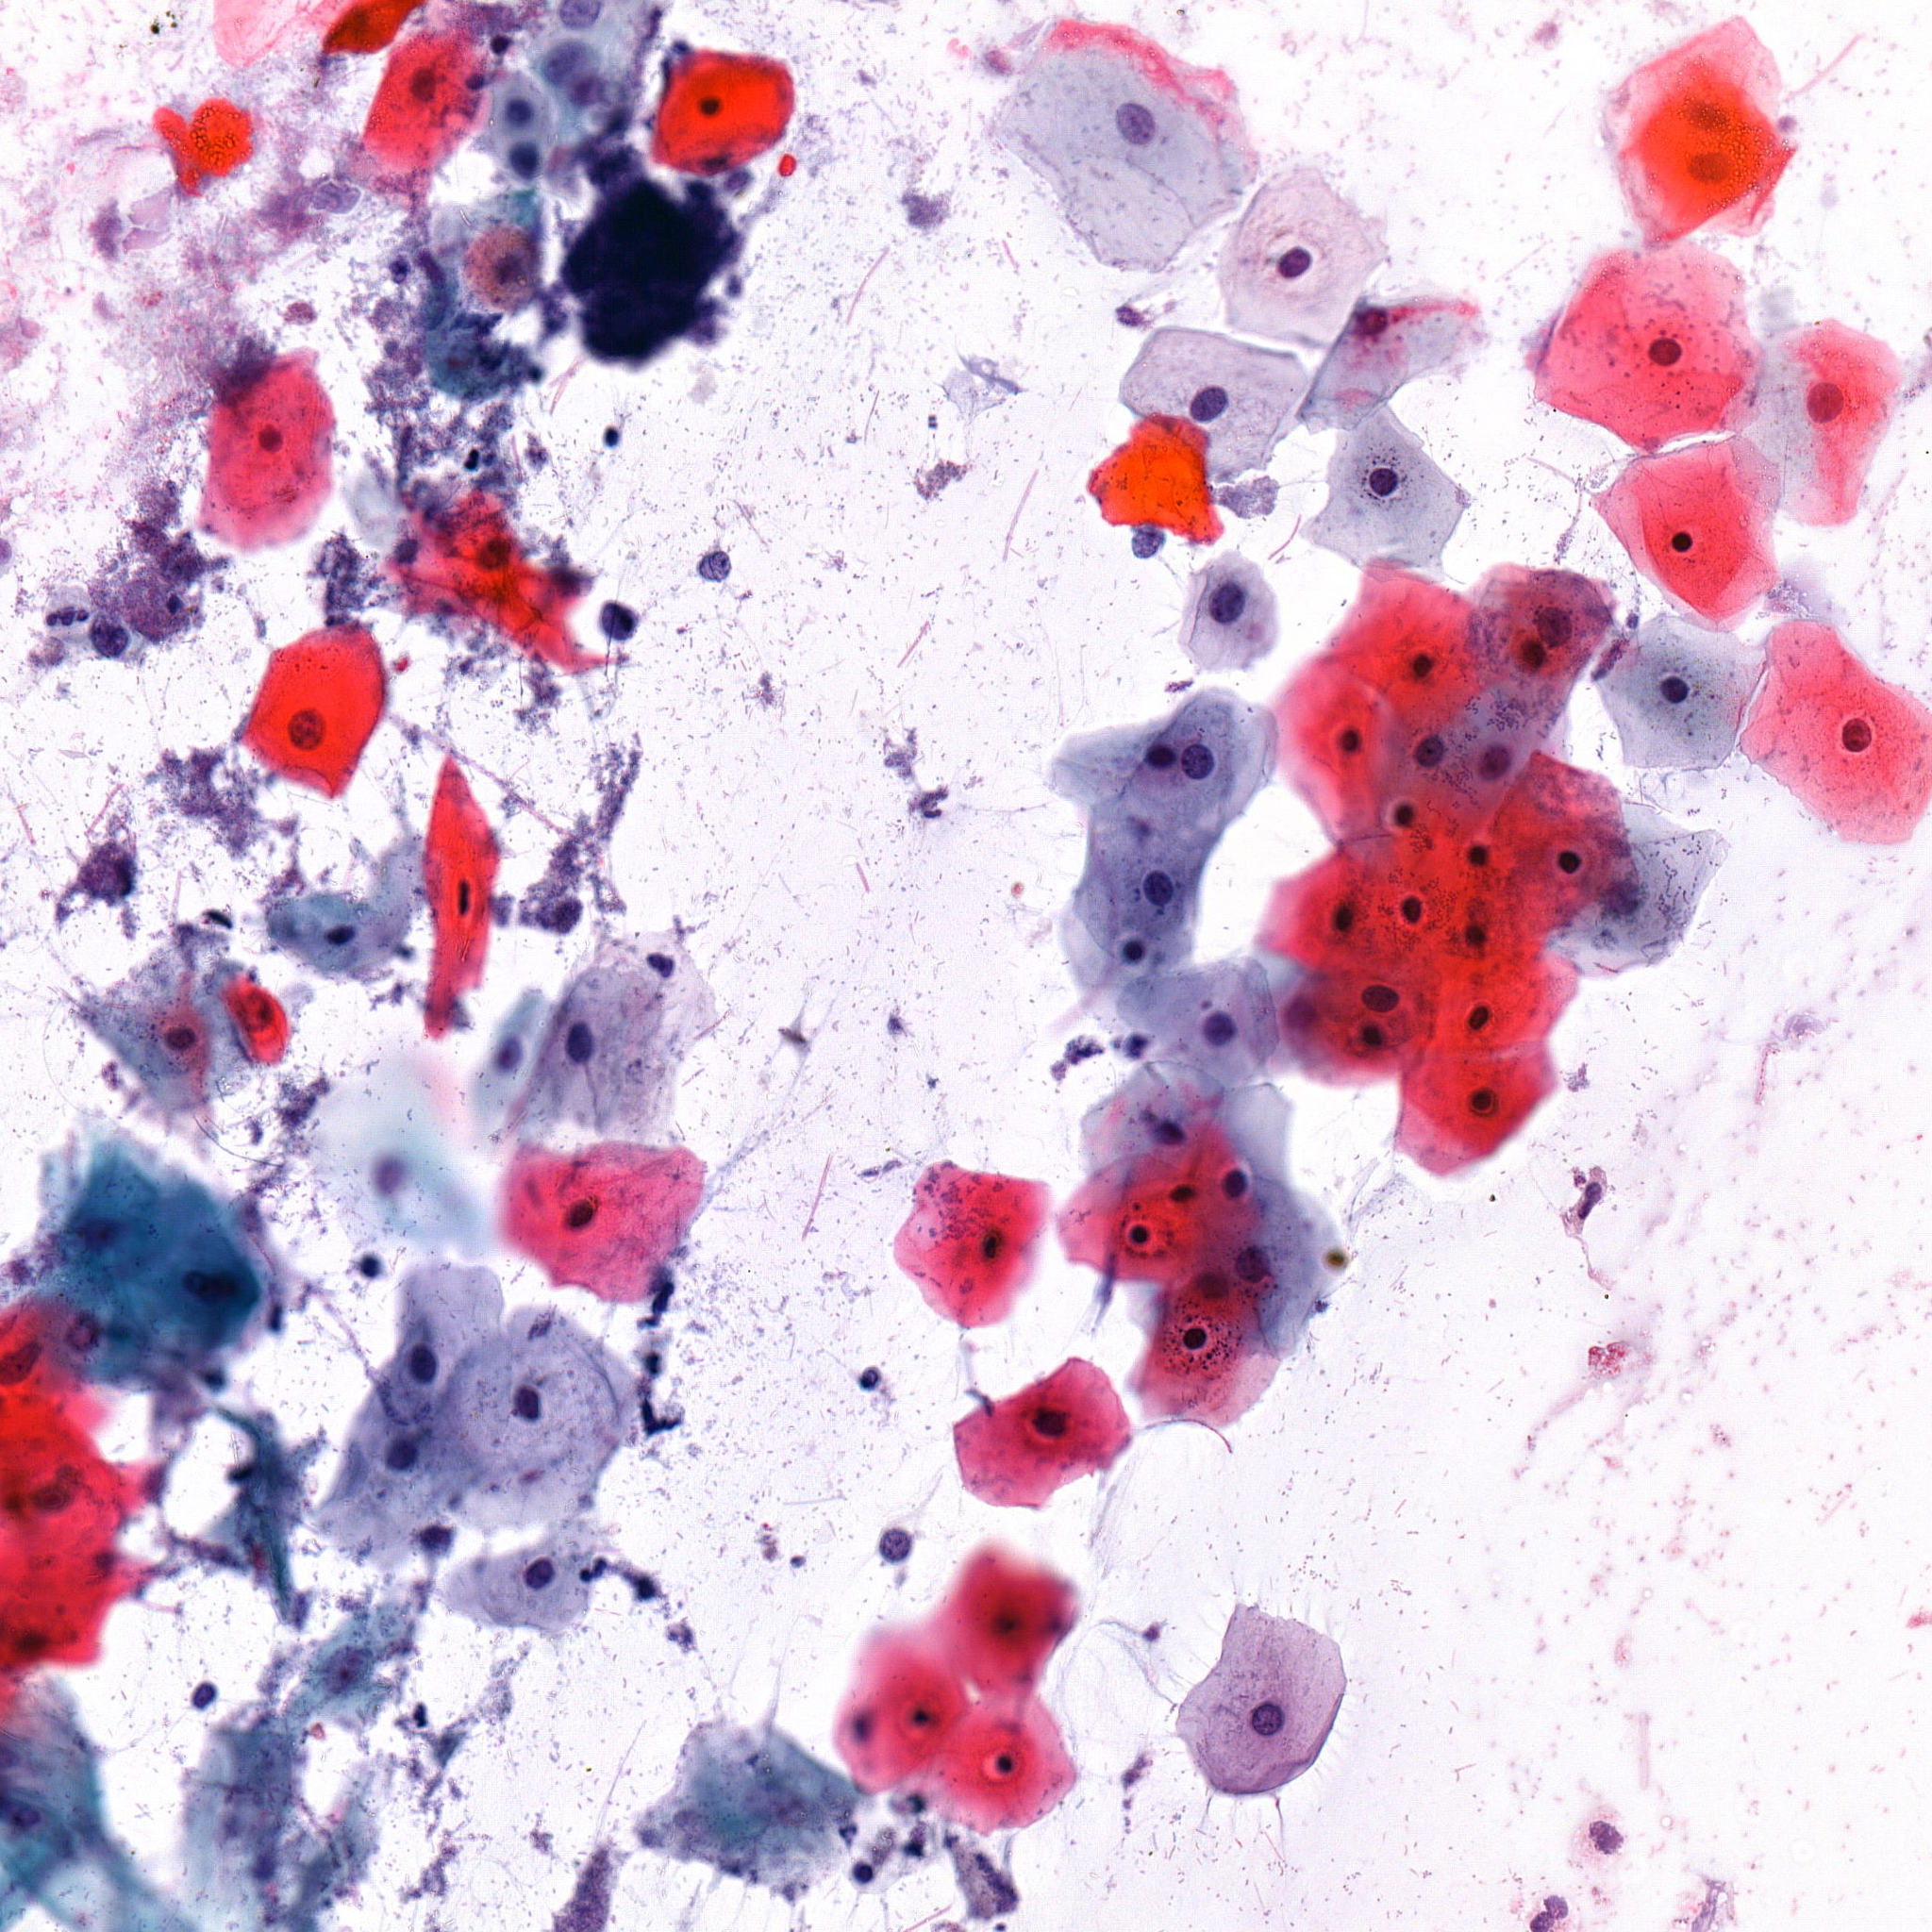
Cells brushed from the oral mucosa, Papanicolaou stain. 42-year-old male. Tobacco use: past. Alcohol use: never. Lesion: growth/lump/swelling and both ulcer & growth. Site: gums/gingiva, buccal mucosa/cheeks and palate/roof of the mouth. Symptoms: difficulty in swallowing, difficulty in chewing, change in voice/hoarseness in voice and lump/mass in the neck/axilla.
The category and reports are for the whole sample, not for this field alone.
The sample was graded category II or III on a scale from I to IV: mild changes up to atypical or suspicious cells, not definitely malignant.
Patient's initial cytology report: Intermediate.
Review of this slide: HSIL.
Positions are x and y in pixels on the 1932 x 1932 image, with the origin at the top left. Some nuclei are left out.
Nuclei: x=423, y=84; x=709, y=107; x=517, y=111; x=1708, y=115; x=1135, y=125; x=1710, y=167; x=1293, y=263; x=1666, y=352; x=1825, y=404; x=1208, y=405; x=271, y=439; x=1383, y=482; x=1683, y=541; x=1227, y=603; x=1532, y=655; x=1423, y=664; x=1674, y=689; x=307, y=730; x=1856, y=735; x=1349, y=739; x=1429, y=752; x=1197, y=762; x=1495, y=762; x=1405, y=814; x=1478, y=856; x=1569, y=862; x=1158, y=889; x=464, y=899; x=1412, y=910; x=1345, y=918; x=341, y=935; x=1477, y=936; x=1133, y=950; x=1380, y=999; x=1300, y=1013; x=1479, y=1018; x=1221, y=1028; x=1372, y=1036; x=181, y=1038; x=581, y=1042; x=511, y=1053; x=1484, y=1102; x=1172, y=1133; x=388, y=1174; x=1235, y=1184; x=1181, y=1193; x=580, y=1216; x=1140, y=1234; x=991, y=1246; x=1252, y=1265; x=1212, y=1285; x=86, y=1332; x=1195, y=1339; x=422, y=1363; x=527, y=1402; x=1049, y=1422; x=402, y=1455; x=53, y=1500; x=435, y=1541; x=106, y=1561; x=541, y=1574; x=1004, y=1625; x=32, y=1642; x=921, y=1717; x=1268, y=1718; x=860, y=1728; x=1005, y=1764; x=25, y=1817; x=863, y=1873